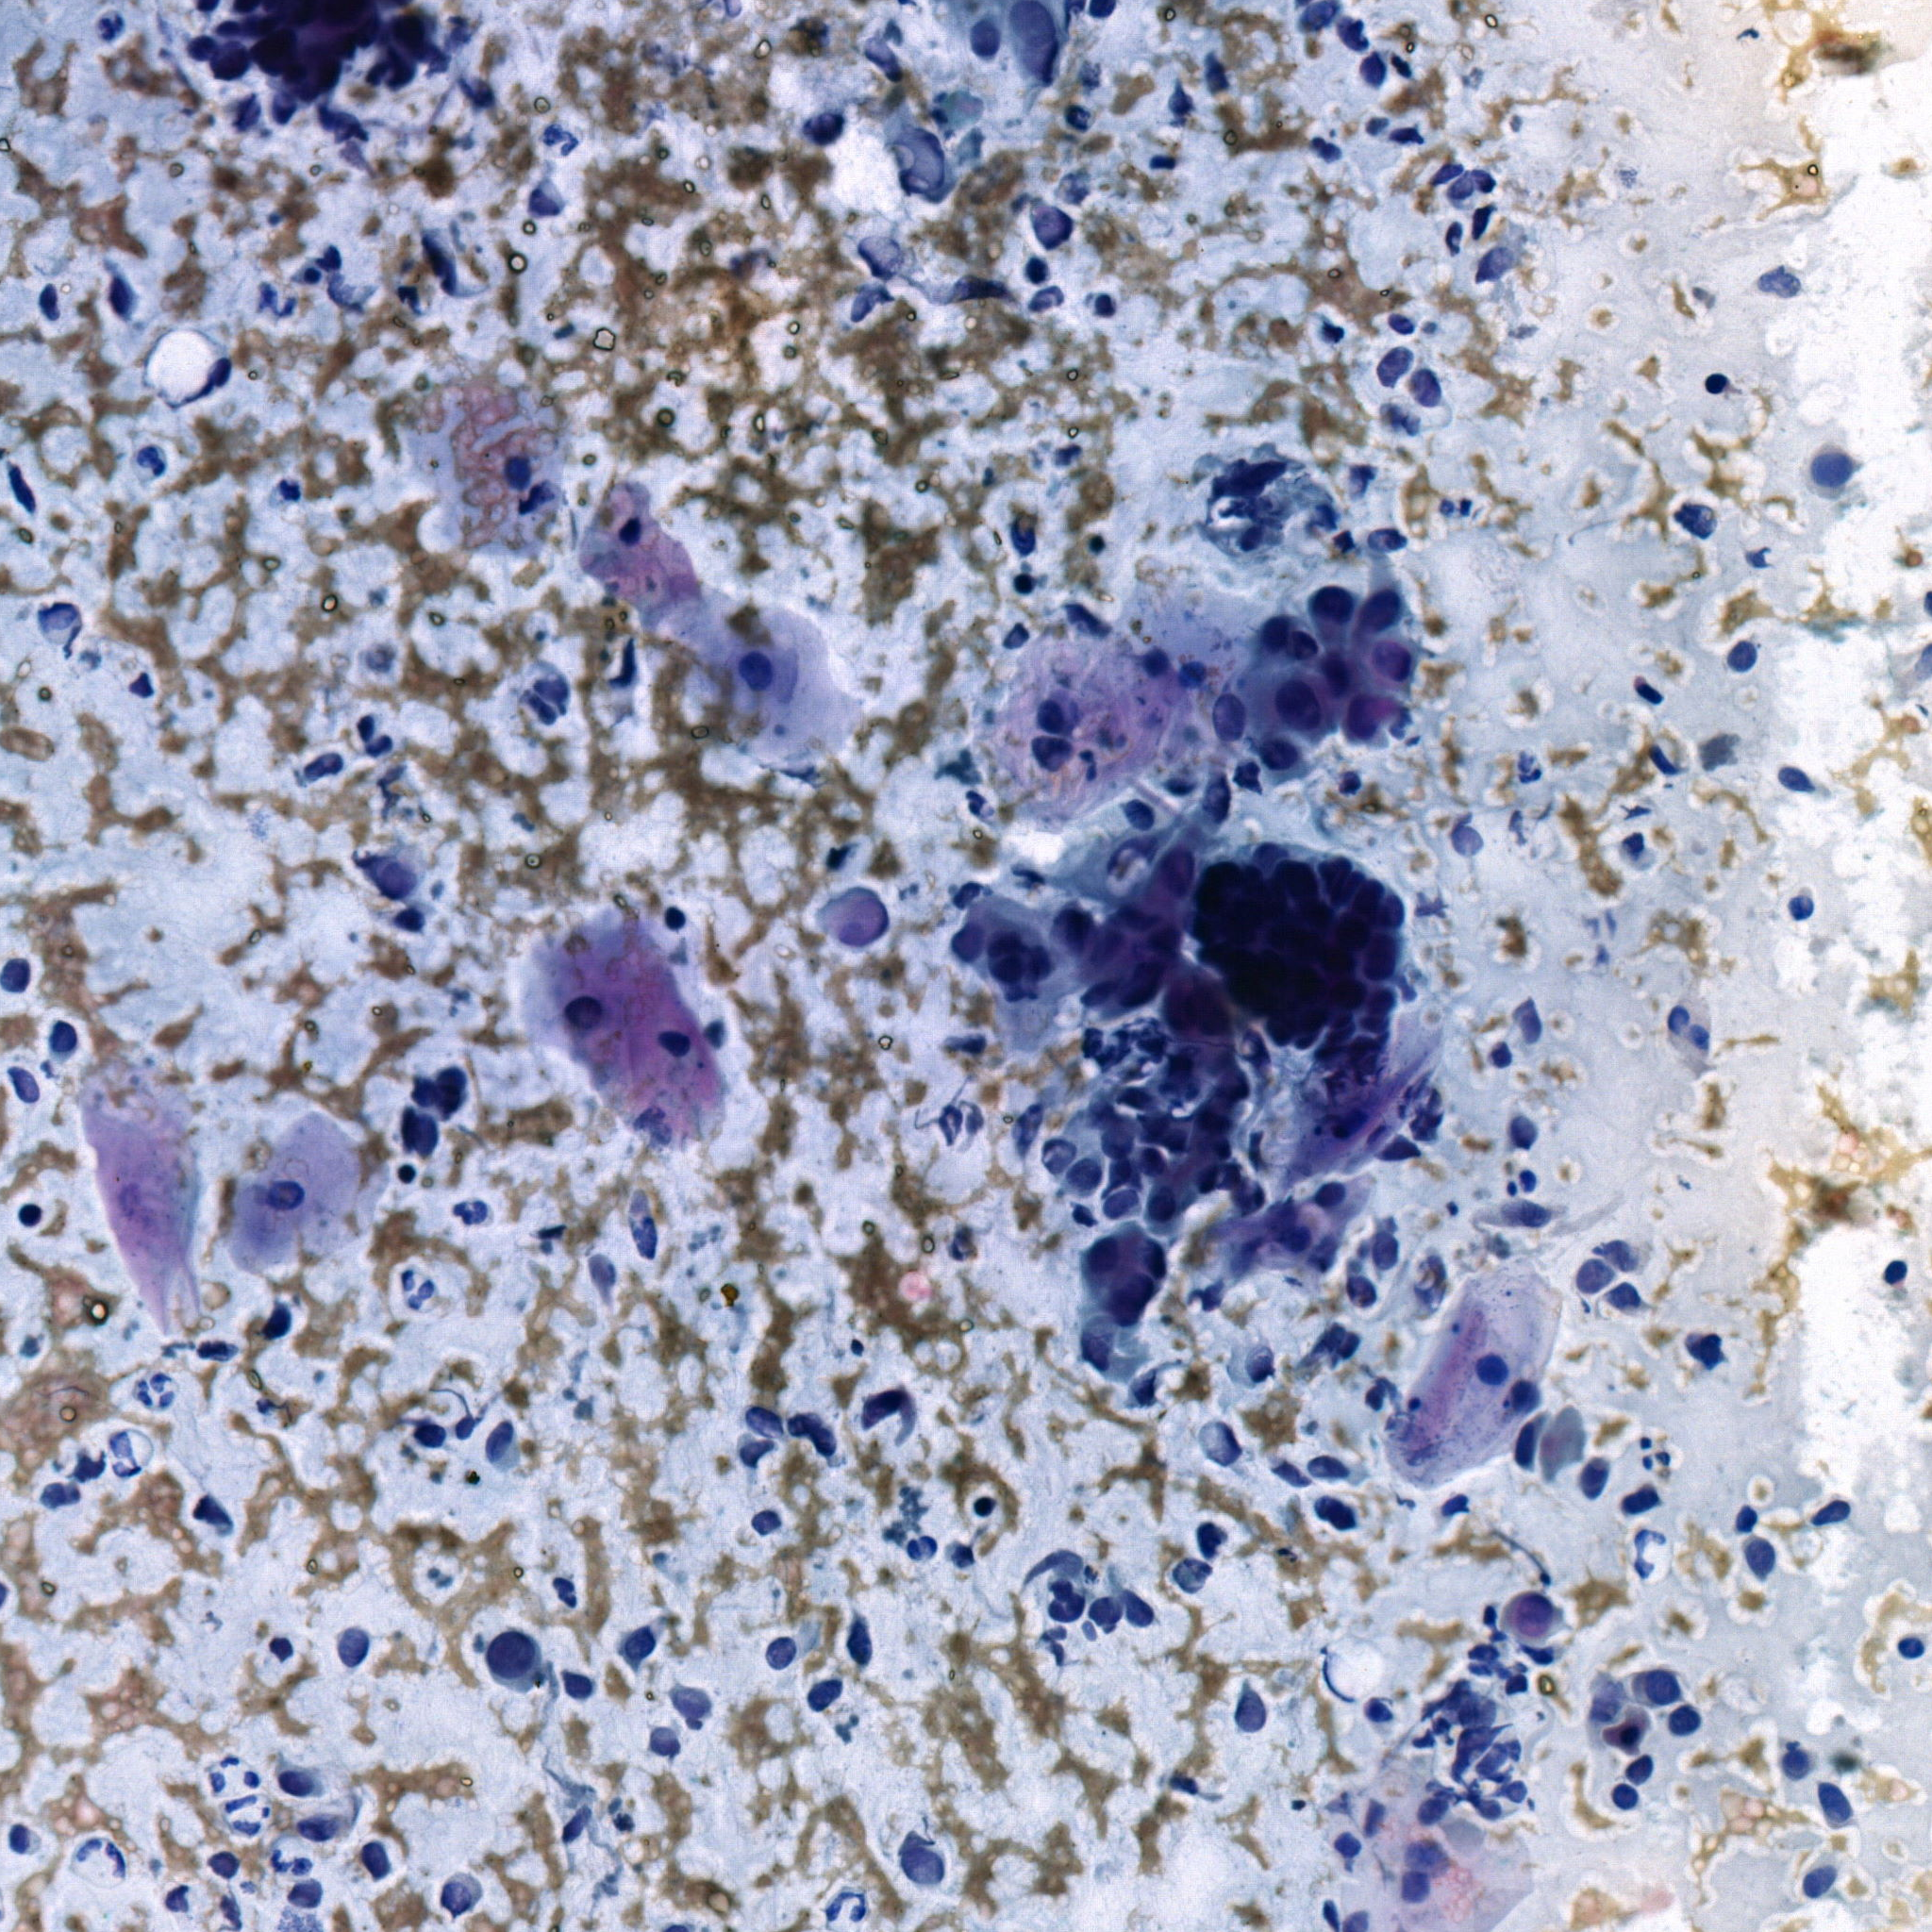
Brush smear from the mouth, Pap stain.
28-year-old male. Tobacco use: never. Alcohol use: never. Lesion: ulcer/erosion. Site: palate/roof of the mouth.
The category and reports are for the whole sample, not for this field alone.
Cytological category of the sample: II or III of IV, mild changes up to atypical or suspicious cells, not definitely malignant.
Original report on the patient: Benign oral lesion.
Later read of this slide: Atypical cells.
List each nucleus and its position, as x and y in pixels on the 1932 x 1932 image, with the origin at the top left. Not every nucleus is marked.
Nuclei: x=984, y=38; x=1331, y=604; x=1379, y=610; x=1274, y=634; x=1303, y=645; x=1391, y=660; x=1334, y=675; x=1297, y=705; x=1363, y=716; x=1229, y=717; x=1278, y=755; x=1177, y=871; x=1140, y=917; x=1074, y=931; x=966, y=941; x=1380, y=957; x=1009, y=968; x=1144, y=984; x=1100, y=993; x=1180, y=1007; x=1211, y=1009; x=1214, y=1122; x=1353, y=1124; x=1329, y=1195; x=1161, y=1202; x=1282, y=1216; x=1294, y=1240; x=1101, y=1254